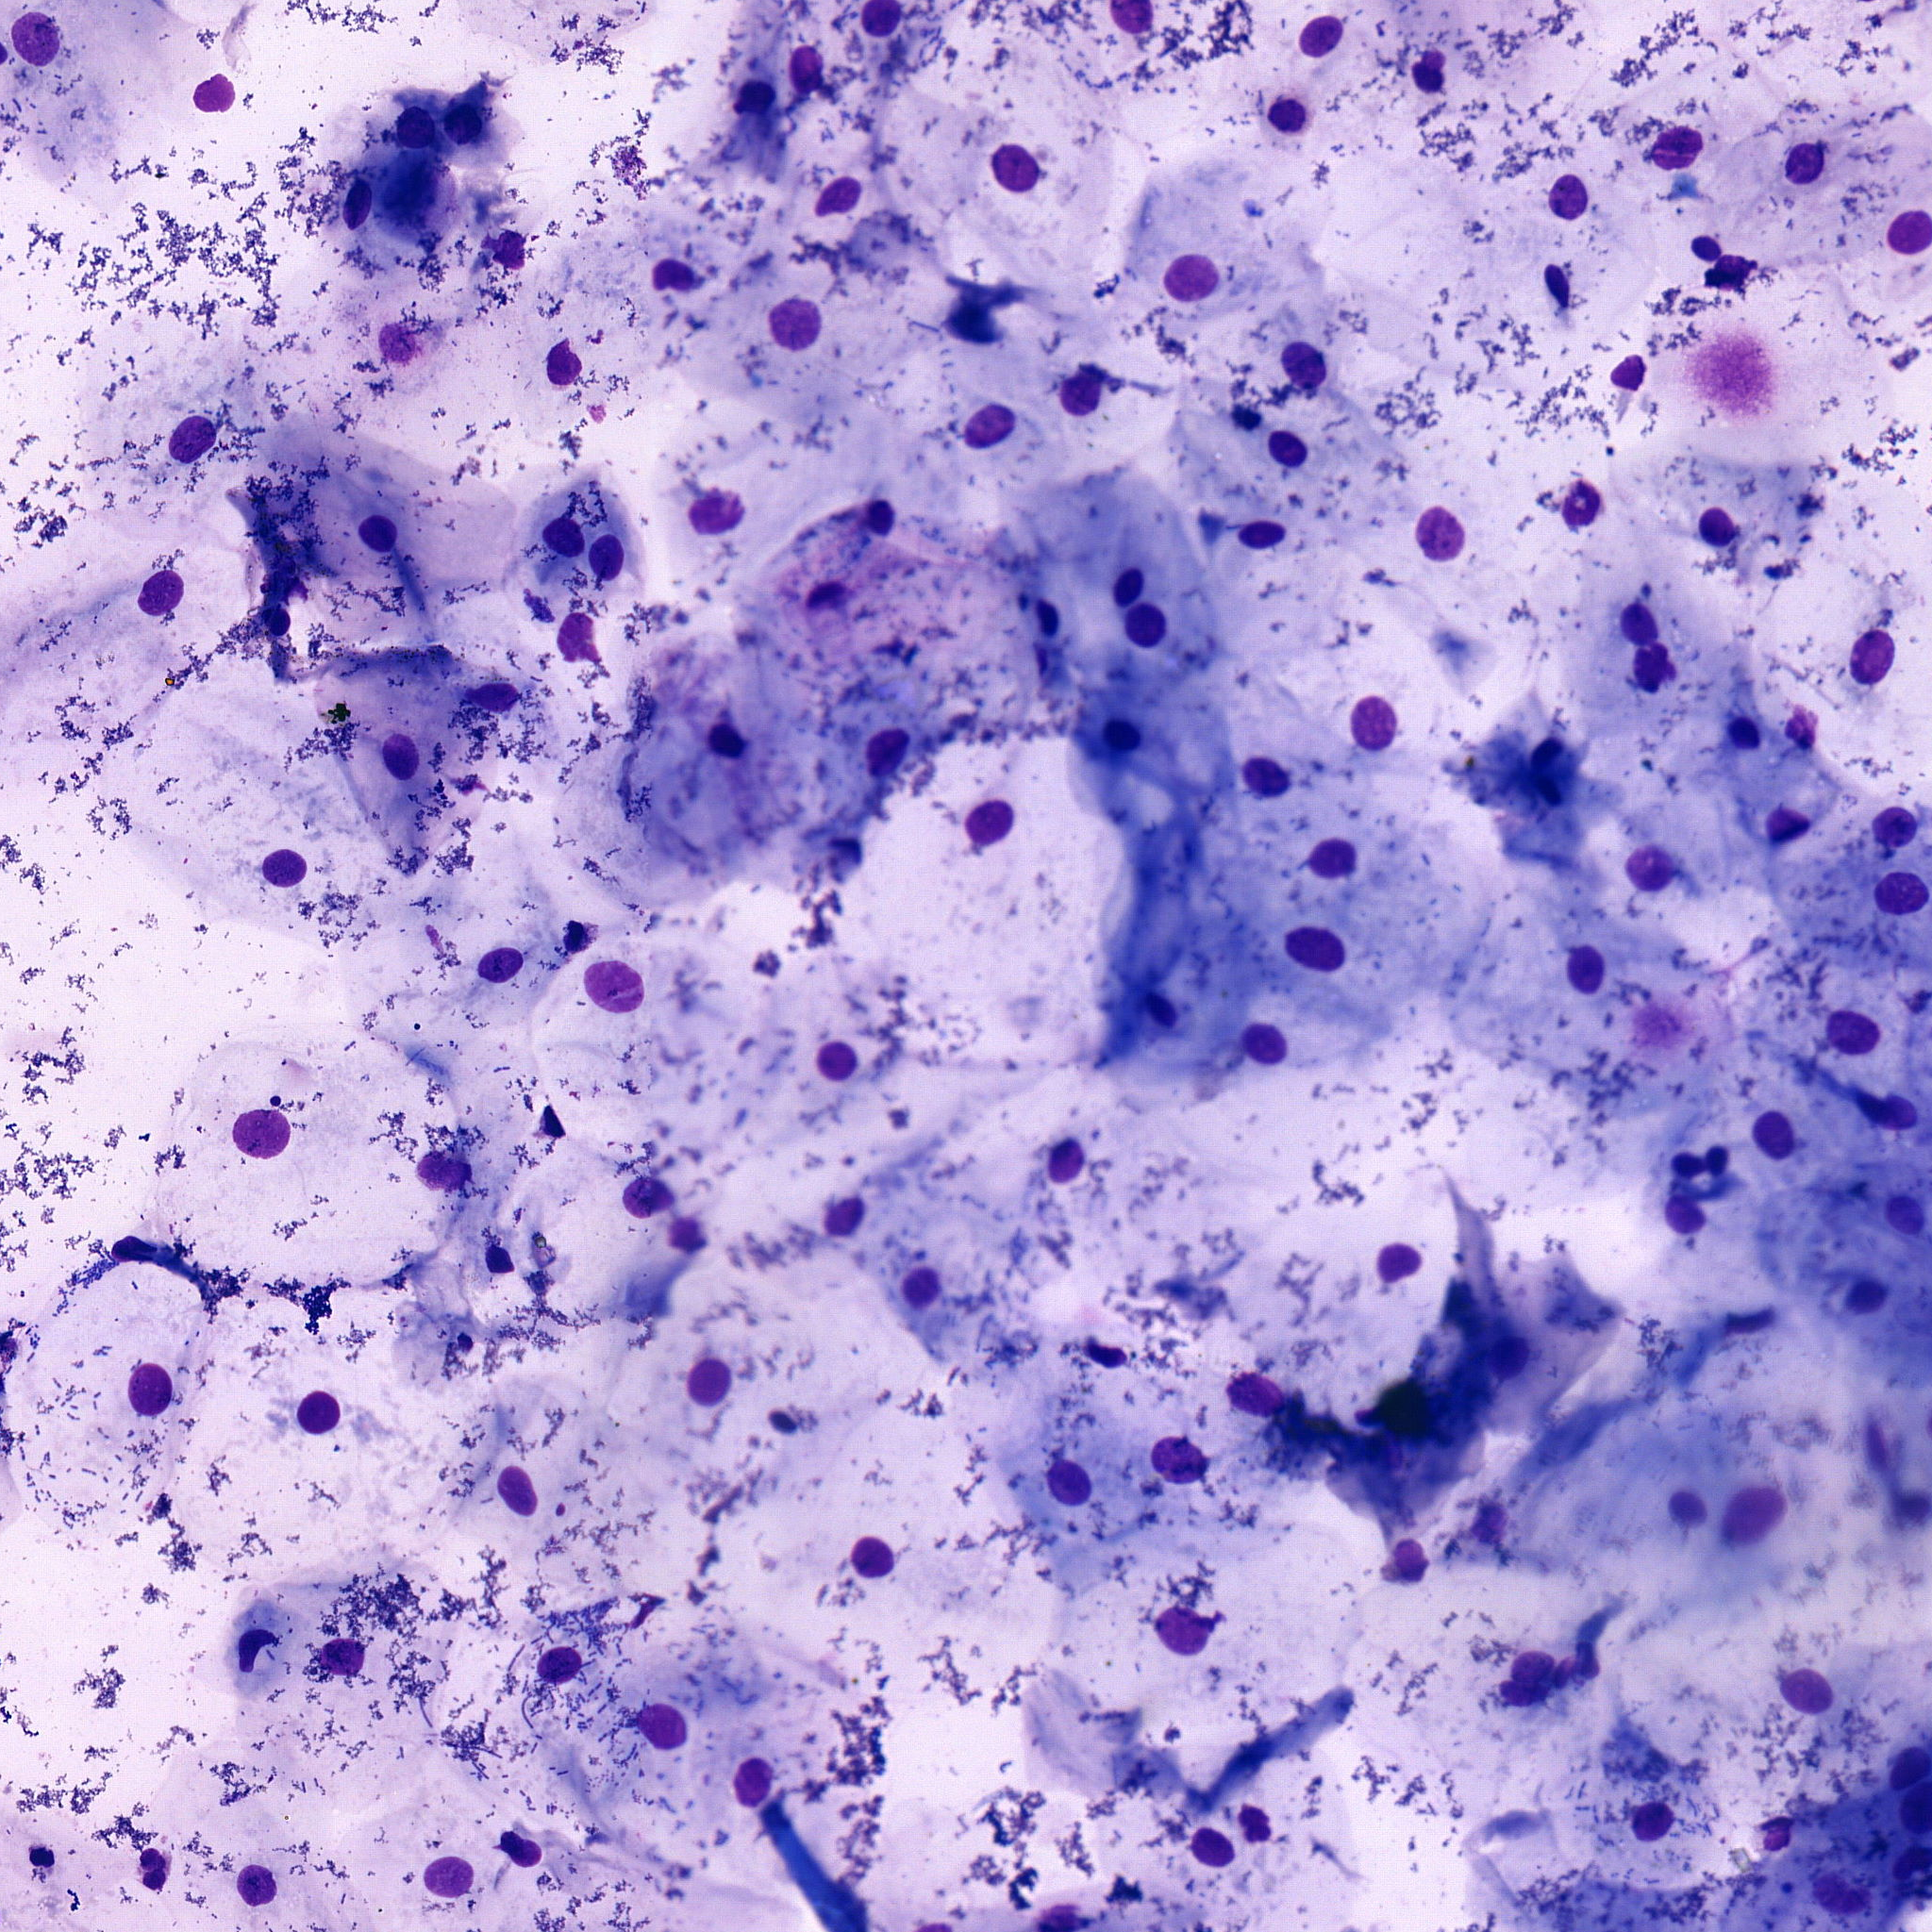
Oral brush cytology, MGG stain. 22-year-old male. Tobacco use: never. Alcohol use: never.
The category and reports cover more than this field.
Sample category I (scale I to IV): normal or benign squamous epithelial cells, no cytological atypia.
Patient's initial cytology report: Normal.
Review of this slide: Normal.
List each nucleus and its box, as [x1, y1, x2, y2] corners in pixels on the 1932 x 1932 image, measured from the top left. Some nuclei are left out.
Nuclei: [1297, 16, 1342, 58]; [10, 12, 58, 67]; [1265, 100, 1305, 131]; [398, 107, 433, 147]; [1654, 128, 1704, 171]; [1786, 143, 1824, 186]; [991, 144, 1041, 192]; [812, 175, 862, 218]; [1548, 174, 1586, 220]; [1885, 208, 1932, 255]; [1163, 253, 1219, 302]; [770, 298, 822, 353]; [1279, 341, 1327, 390]; [1060, 370, 1104, 417]; [963, 403, 1015, 447]; [168, 417, 215, 463]; [1267, 428, 1306, 468]; [1697, 505, 1735, 548]; [358, 514, 398, 553]; [540, 516, 586, 558]; [587, 533, 625, 583]; [138, 570, 185, 615]; [1620, 603, 1658, 646]; [1849, 630, 1896, 685]; [1350, 693, 1396, 753]; [1103, 722, 1140, 751]; [708, 724, 744, 762]; [865, 727, 908, 778]; [382, 732, 420, 781]; [1244, 757, 1291, 798]; [1766, 806, 1811, 846]; [1873, 807, 1918, 849]; [1310, 839, 1357, 878]; [1625, 845, 1677, 891]; [1875, 874, 1930, 914]; [1285, 926, 1346, 973]; [476, 947, 523, 986]; [1566, 943, 1605, 995]; [583, 961, 642, 1011]; [1145, 992, 1176, 1028]; [1825, 1011, 1881, 1055]; [1242, 1024, 1287, 1065]; [817, 1040, 858, 1082]; [233, 1110, 290, 1158]; [1752, 1111, 1795, 1160]; [1047, 1137, 1087, 1186]; [415, 1152, 473, 1191]; [622, 1175, 674, 1218]; [1884, 1193, 1924, 1235]; [824, 1196, 863, 1240]; [1377, 1244, 1422, 1281]; [901, 1264, 941, 1313]; [1846, 1278, 1885, 1314]; [1490, 1334, 1528, 1381]; [686, 1357, 731, 1409]; [128, 1363, 172, 1416]; [1223, 1372, 1282, 1414]; [298, 1391, 339, 1435]; [1150, 1437, 1208, 1486]; [1044, 1460, 1091, 1506]; [1667, 1491, 1707, 1526]; [1722, 1485, 1788, 1545]; [850, 1533, 894, 1579]; [321, 1638, 365, 1677]; [538, 1645, 580, 1686]; [637, 1705, 686, 1749]; [735, 1756, 772, 1807]; [237, 1864, 279, 1907]